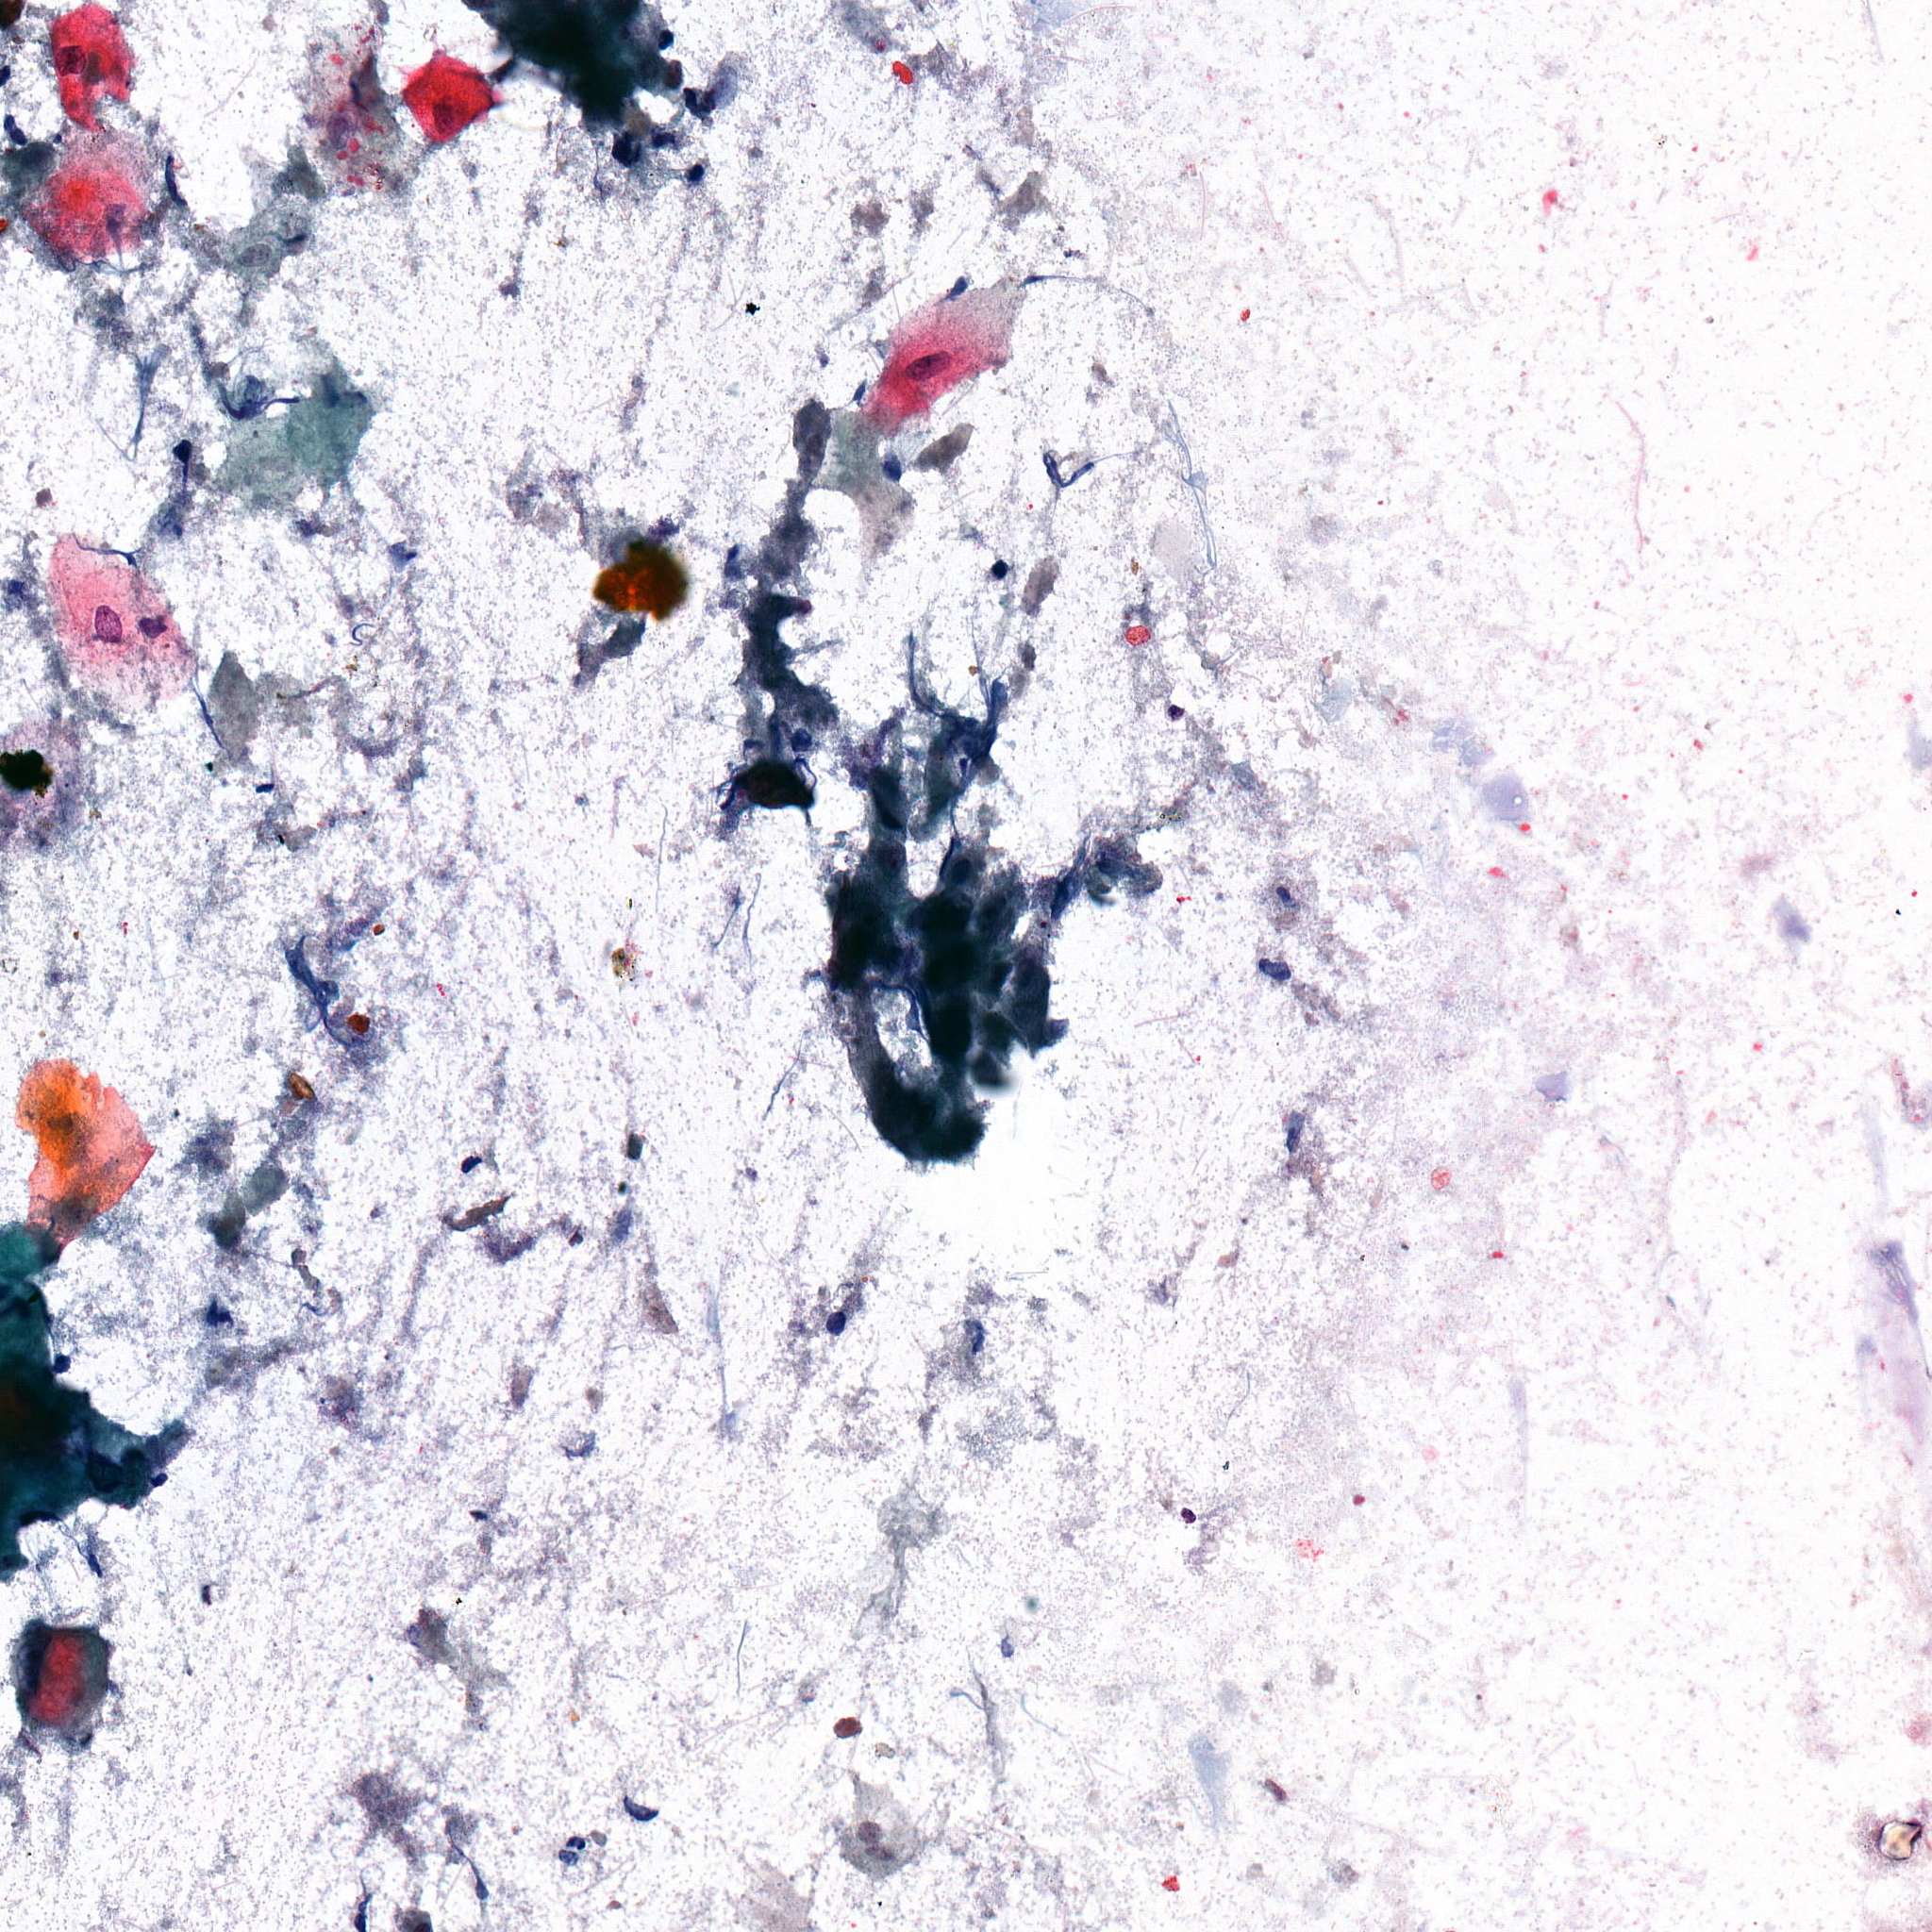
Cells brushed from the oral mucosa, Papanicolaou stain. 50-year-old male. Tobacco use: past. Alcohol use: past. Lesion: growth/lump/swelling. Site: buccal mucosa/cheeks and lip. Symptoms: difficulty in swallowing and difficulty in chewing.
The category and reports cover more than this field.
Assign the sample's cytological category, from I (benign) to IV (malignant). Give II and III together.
Category IV: malignant cells with marked atypia.
Patient's initial cytology report: Squamous cell carcinoma.
Review of this slide: Many malignant cells clusters but obscured; SCC.
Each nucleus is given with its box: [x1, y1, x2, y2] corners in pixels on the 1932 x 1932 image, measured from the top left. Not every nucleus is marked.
Nuclei: [57, 45, 85, 76]; [433, 105, 453, 132]; [327, 113, 348, 149]; [105, 205, 125, 233]; [906, 351, 955, 382]; [93, 605, 123, 643]